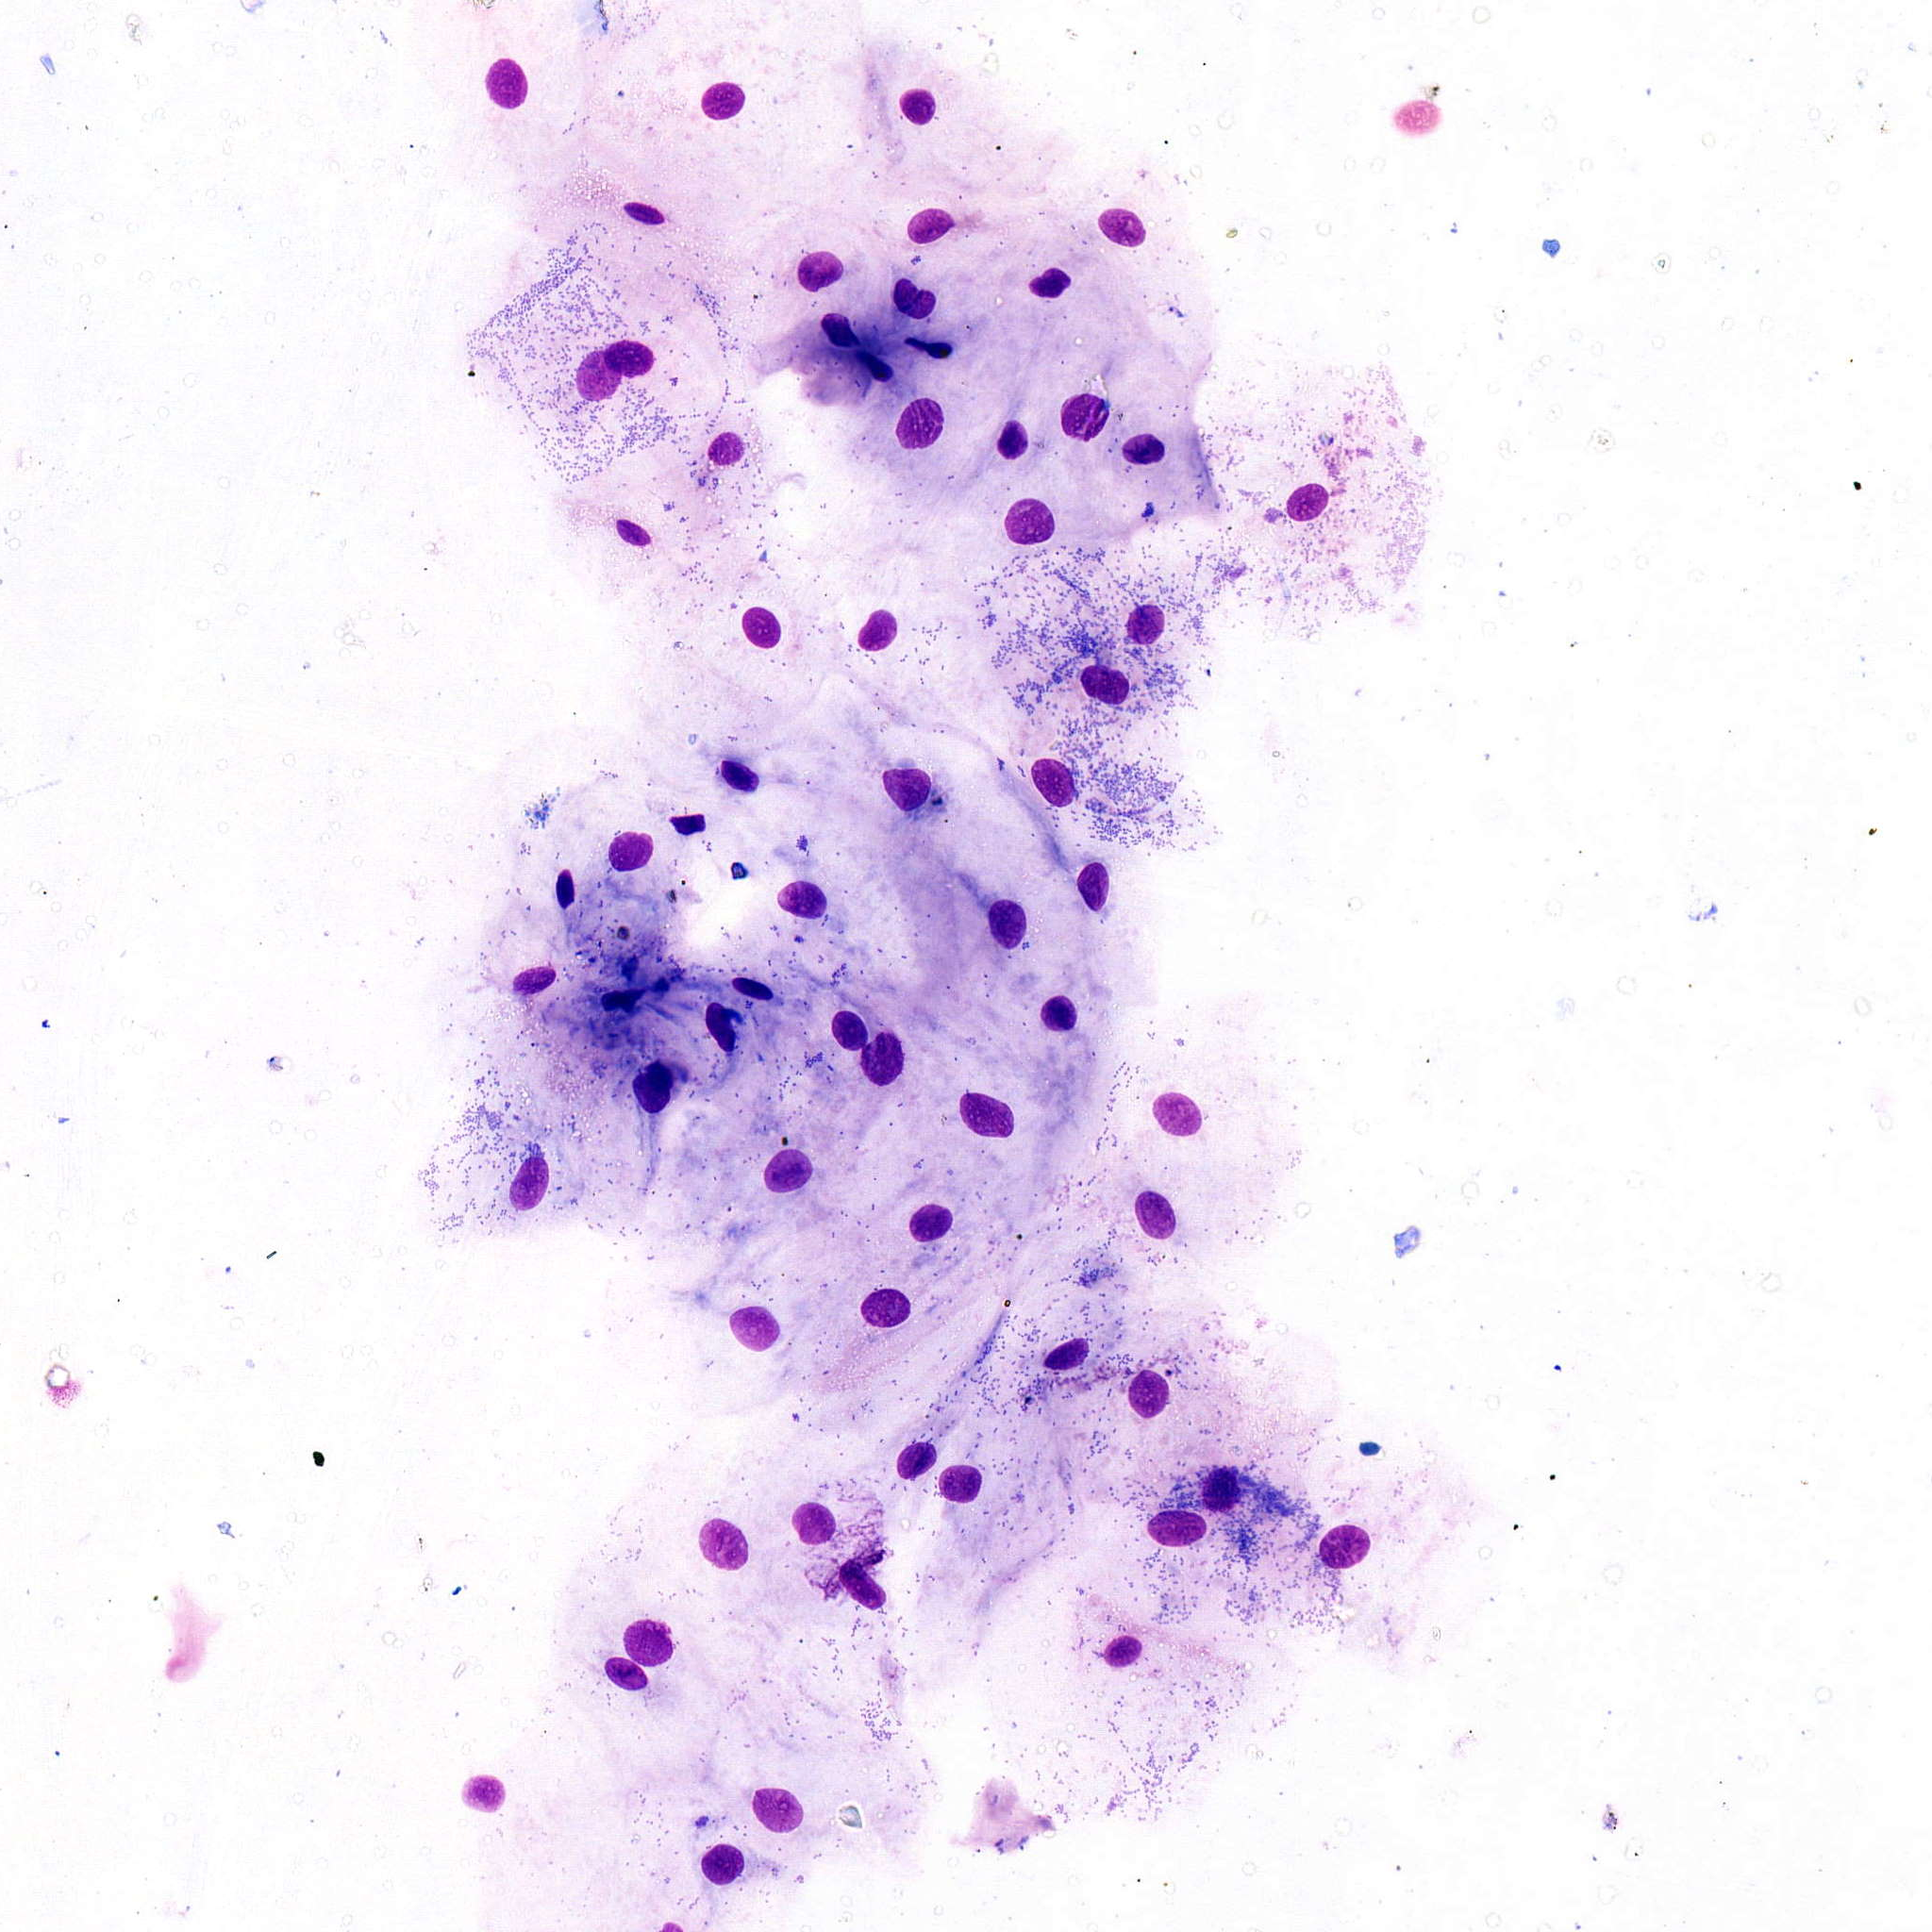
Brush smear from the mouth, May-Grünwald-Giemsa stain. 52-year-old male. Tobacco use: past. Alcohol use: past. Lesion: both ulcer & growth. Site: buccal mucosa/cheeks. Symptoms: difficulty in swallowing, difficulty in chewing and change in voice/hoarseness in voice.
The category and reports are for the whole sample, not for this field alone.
The sample was graded category I on a scale from I to IV: normal or benign squamous epithelial cells, no cytological atypia.
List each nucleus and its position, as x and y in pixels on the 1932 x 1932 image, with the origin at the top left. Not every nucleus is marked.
Nuclei: x=506, y=83; x=723, y=100; x=917, y=106; x=644, y=213; x=930, y=225; x=1121, y=227; x=820, y=271; x=906, y=296; x=922, y=305; x=630, y=358; x=598, y=375; x=1085, y=417; x=919, y=423; x=1012, y=440; x=726, y=448; x=1143, y=449; x=1307, y=502; x=1029, y=521; x=633, y=532; x=1144, y=624; x=760, y=627; x=877, y=630; x=1105, y=684; x=739, y=775; x=1053, y=783; x=906, y=789; x=630, y=851; x=1092, y=886; x=566, y=890; x=801, y=899; x=1007, y=924; x=533, y=980; x=753, y=989; x=1058, y=1013; x=721, y=1028; x=849, y=1030; x=883, y=1059; x=652, y=1092; x=1177, y=1114; x=986, y=1114; x=787, y=1170; x=528, y=1180; x=1154, y=1215; x=930, y=1222; x=884, y=1307; x=753, y=1328; x=1067, y=1354; x=1147, y=1393; x=916, y=1460; x=959, y=1483; x=813, y=1523; x=1176, y=1527; x=723, y=1544; x=1343, y=1546; x=862, y=1585; x=648, y=1643; x=1120, y=1651; x=625, y=1673; x=777, y=1810; x=722, y=1864
Patient's initial cytology report: Normal.
Review of this slide: Normal.